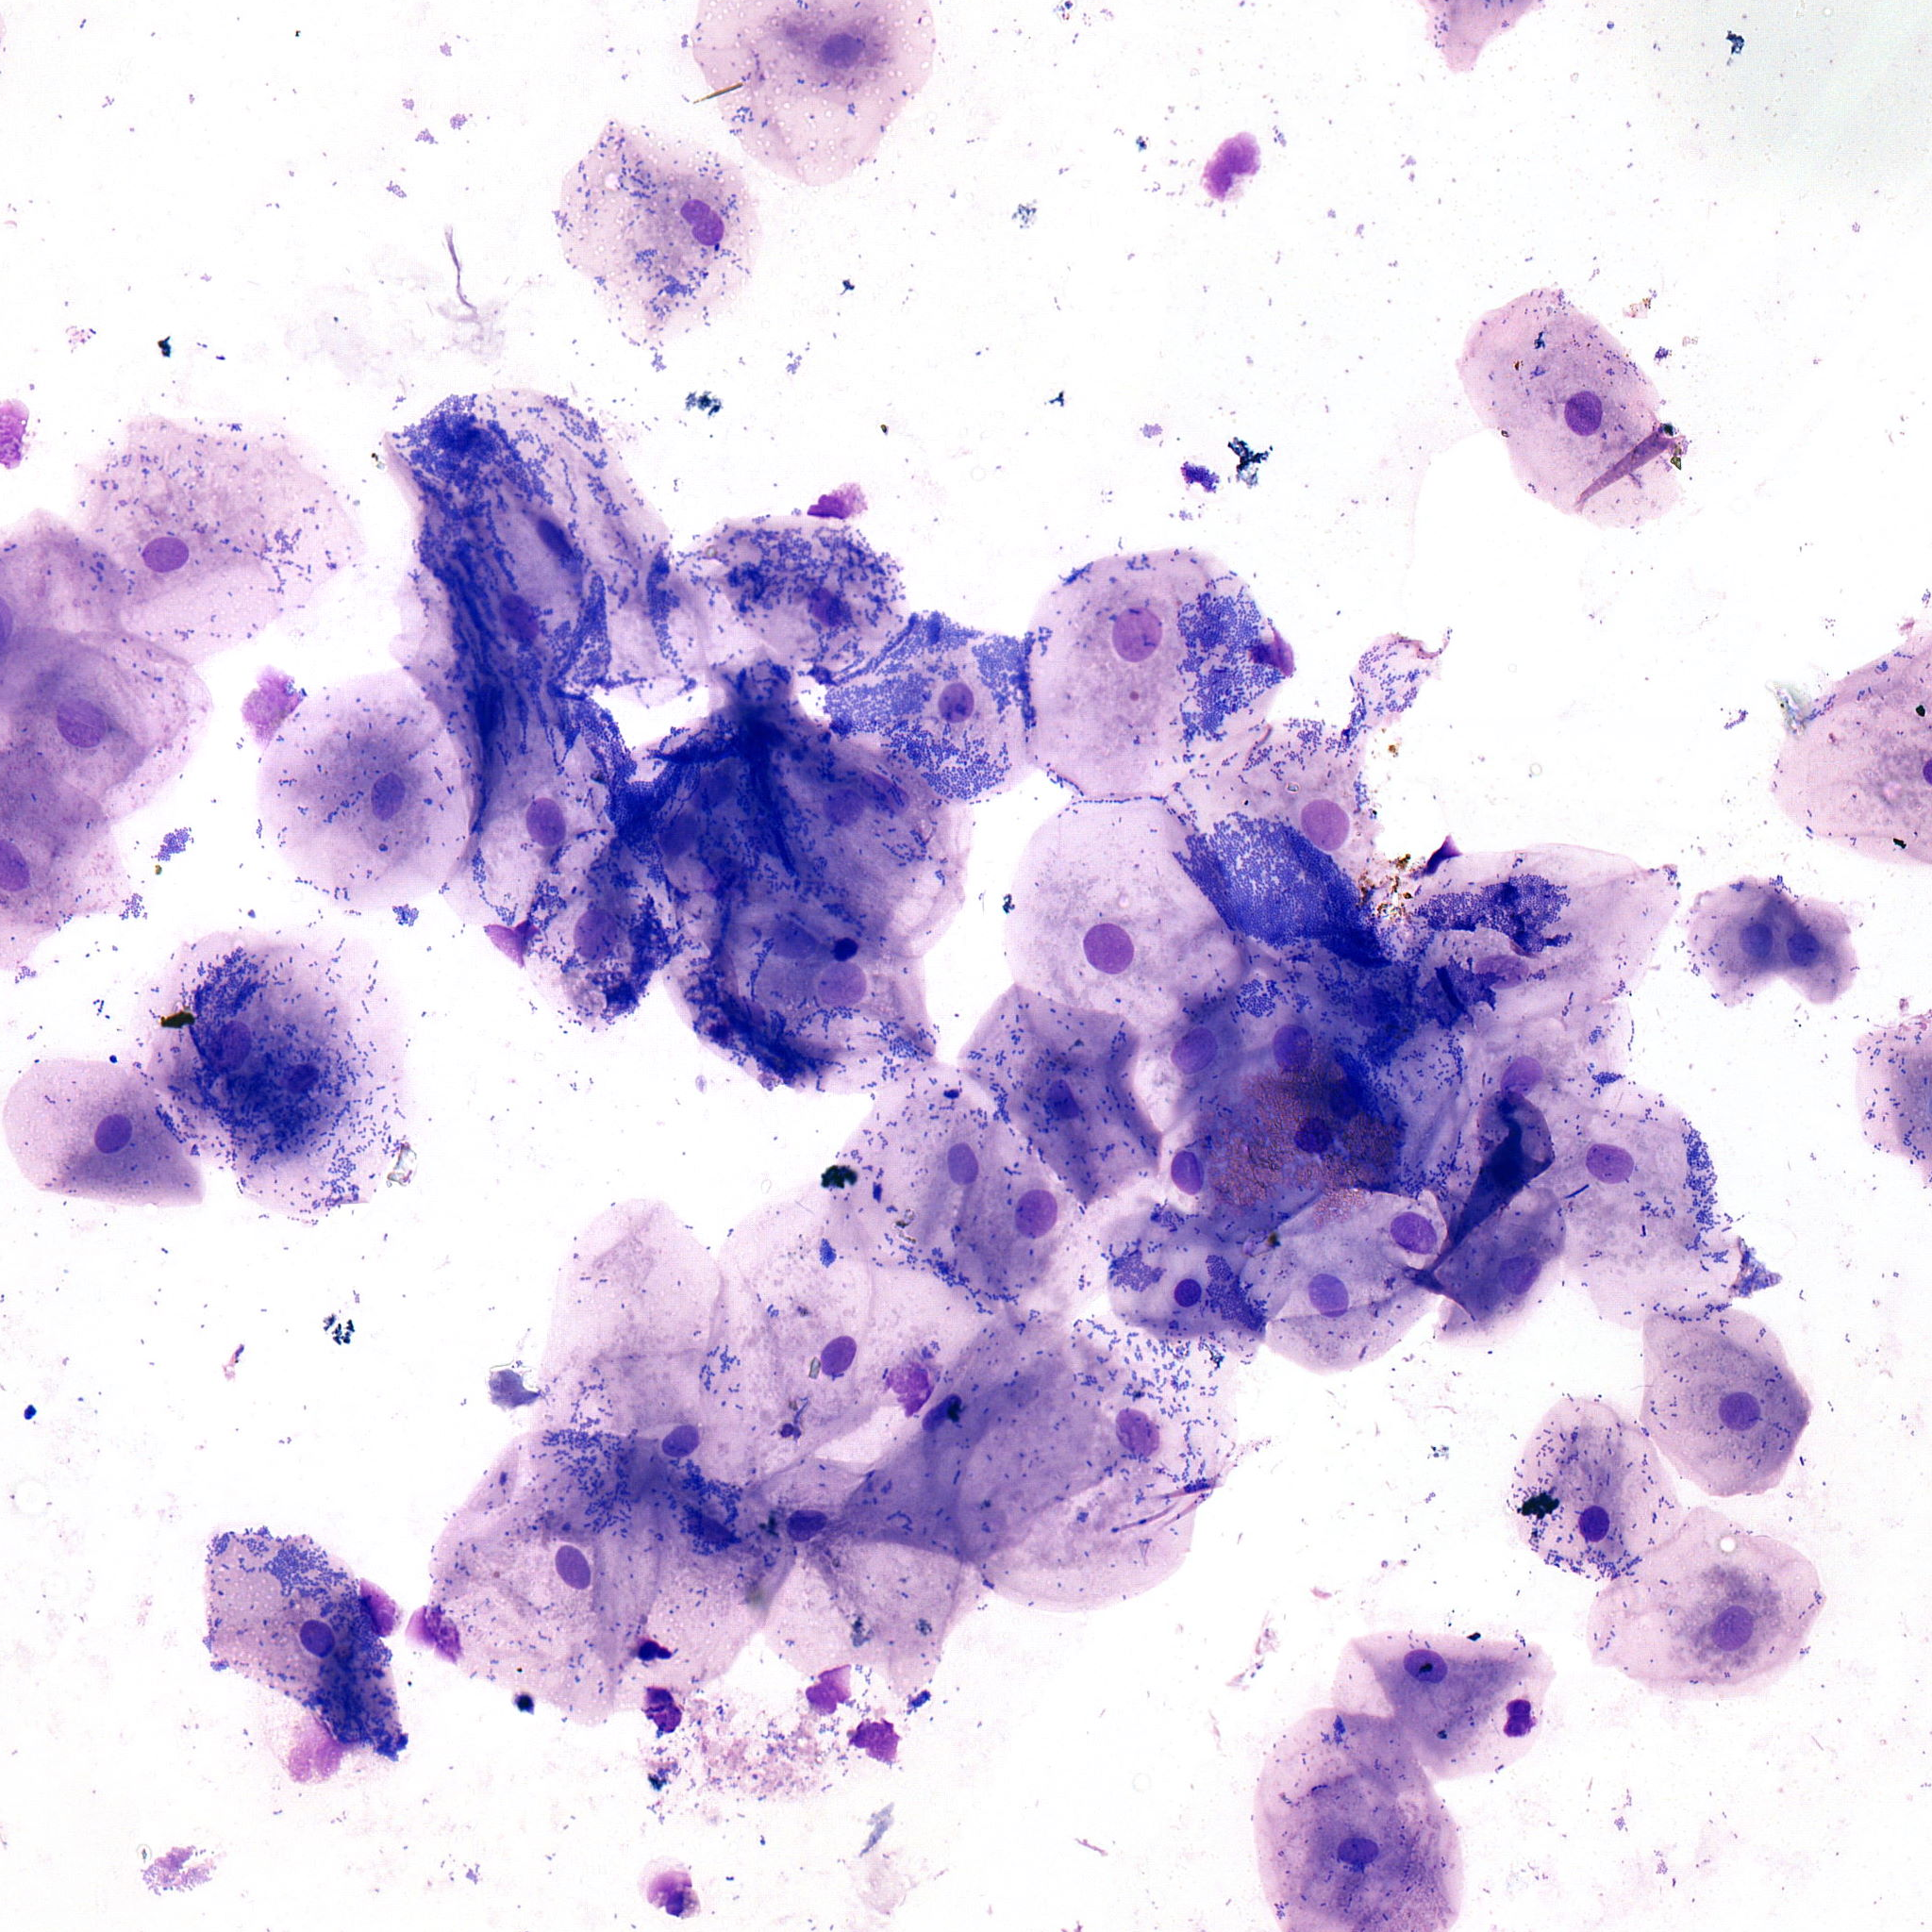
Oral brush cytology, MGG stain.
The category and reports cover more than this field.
The sample was graded category I on a scale from I to IV: normal or benign squamous epithelial cells, no cytological atypia.
Original report on the patient: Normal.
Later read of this slide: Inflammation.
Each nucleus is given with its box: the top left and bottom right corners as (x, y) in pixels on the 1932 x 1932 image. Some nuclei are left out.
Nuclei: (819, 32), (863, 68); (680, 199), (724, 244); (1565, 390), (1603, 435); (142, 537), (188, 572); (808, 589), (845, 627); (500, 594), (537, 644); (1111, 606), (1161, 661); (940, 683), (974, 722); (54, 696), (108, 749); (369, 773), (405, 818); (824, 791), (861, 825); (525, 795), (566, 849); (1301, 798), (1349, 851); (659, 812), (698, 856); (0, 840), (29, 891); (574, 904), (617, 959); (767, 921), (816, 959); (1740, 924), (1774, 957); (1787, 931), (1818, 964); (1082, 924), (1133, 974); (1476, 956), (1529, 988); (812, 959), (866, 1007); (211, 1022), (250, 1073); (1273, 1024), (1311, 1071); (1173, 1025), (1217, 1073); (1499, 1054), (1545, 1097); (1046, 1079), (1079, 1119); (95, 1114), (132, 1153); (1296, 1121), (1330, 1153); (945, 1142), (977, 1184); (1584, 1144), (1632, 1182); (1170, 1149), (1205, 1195); (1014, 1190), (1058, 1236); (1389, 1211), (1437, 1256); (1500, 1257), (1541, 1293); (1173, 1277), (1202, 1307); (1307, 1274), (1349, 1316); (820, 1337), (855, 1376); (1715, 1389), (1761, 1434); (1113, 1407), (1158, 1457); (662, 1425), (699, 1457); (1577, 1506), (1608, 1540); (786, 1510), (827, 1541); (557, 1546), (591, 1588); (1709, 1604), (1753, 1650); (300, 1621), (336, 1657); (1401, 1648), (1446, 1683); (1334, 1834), (1376, 1868)